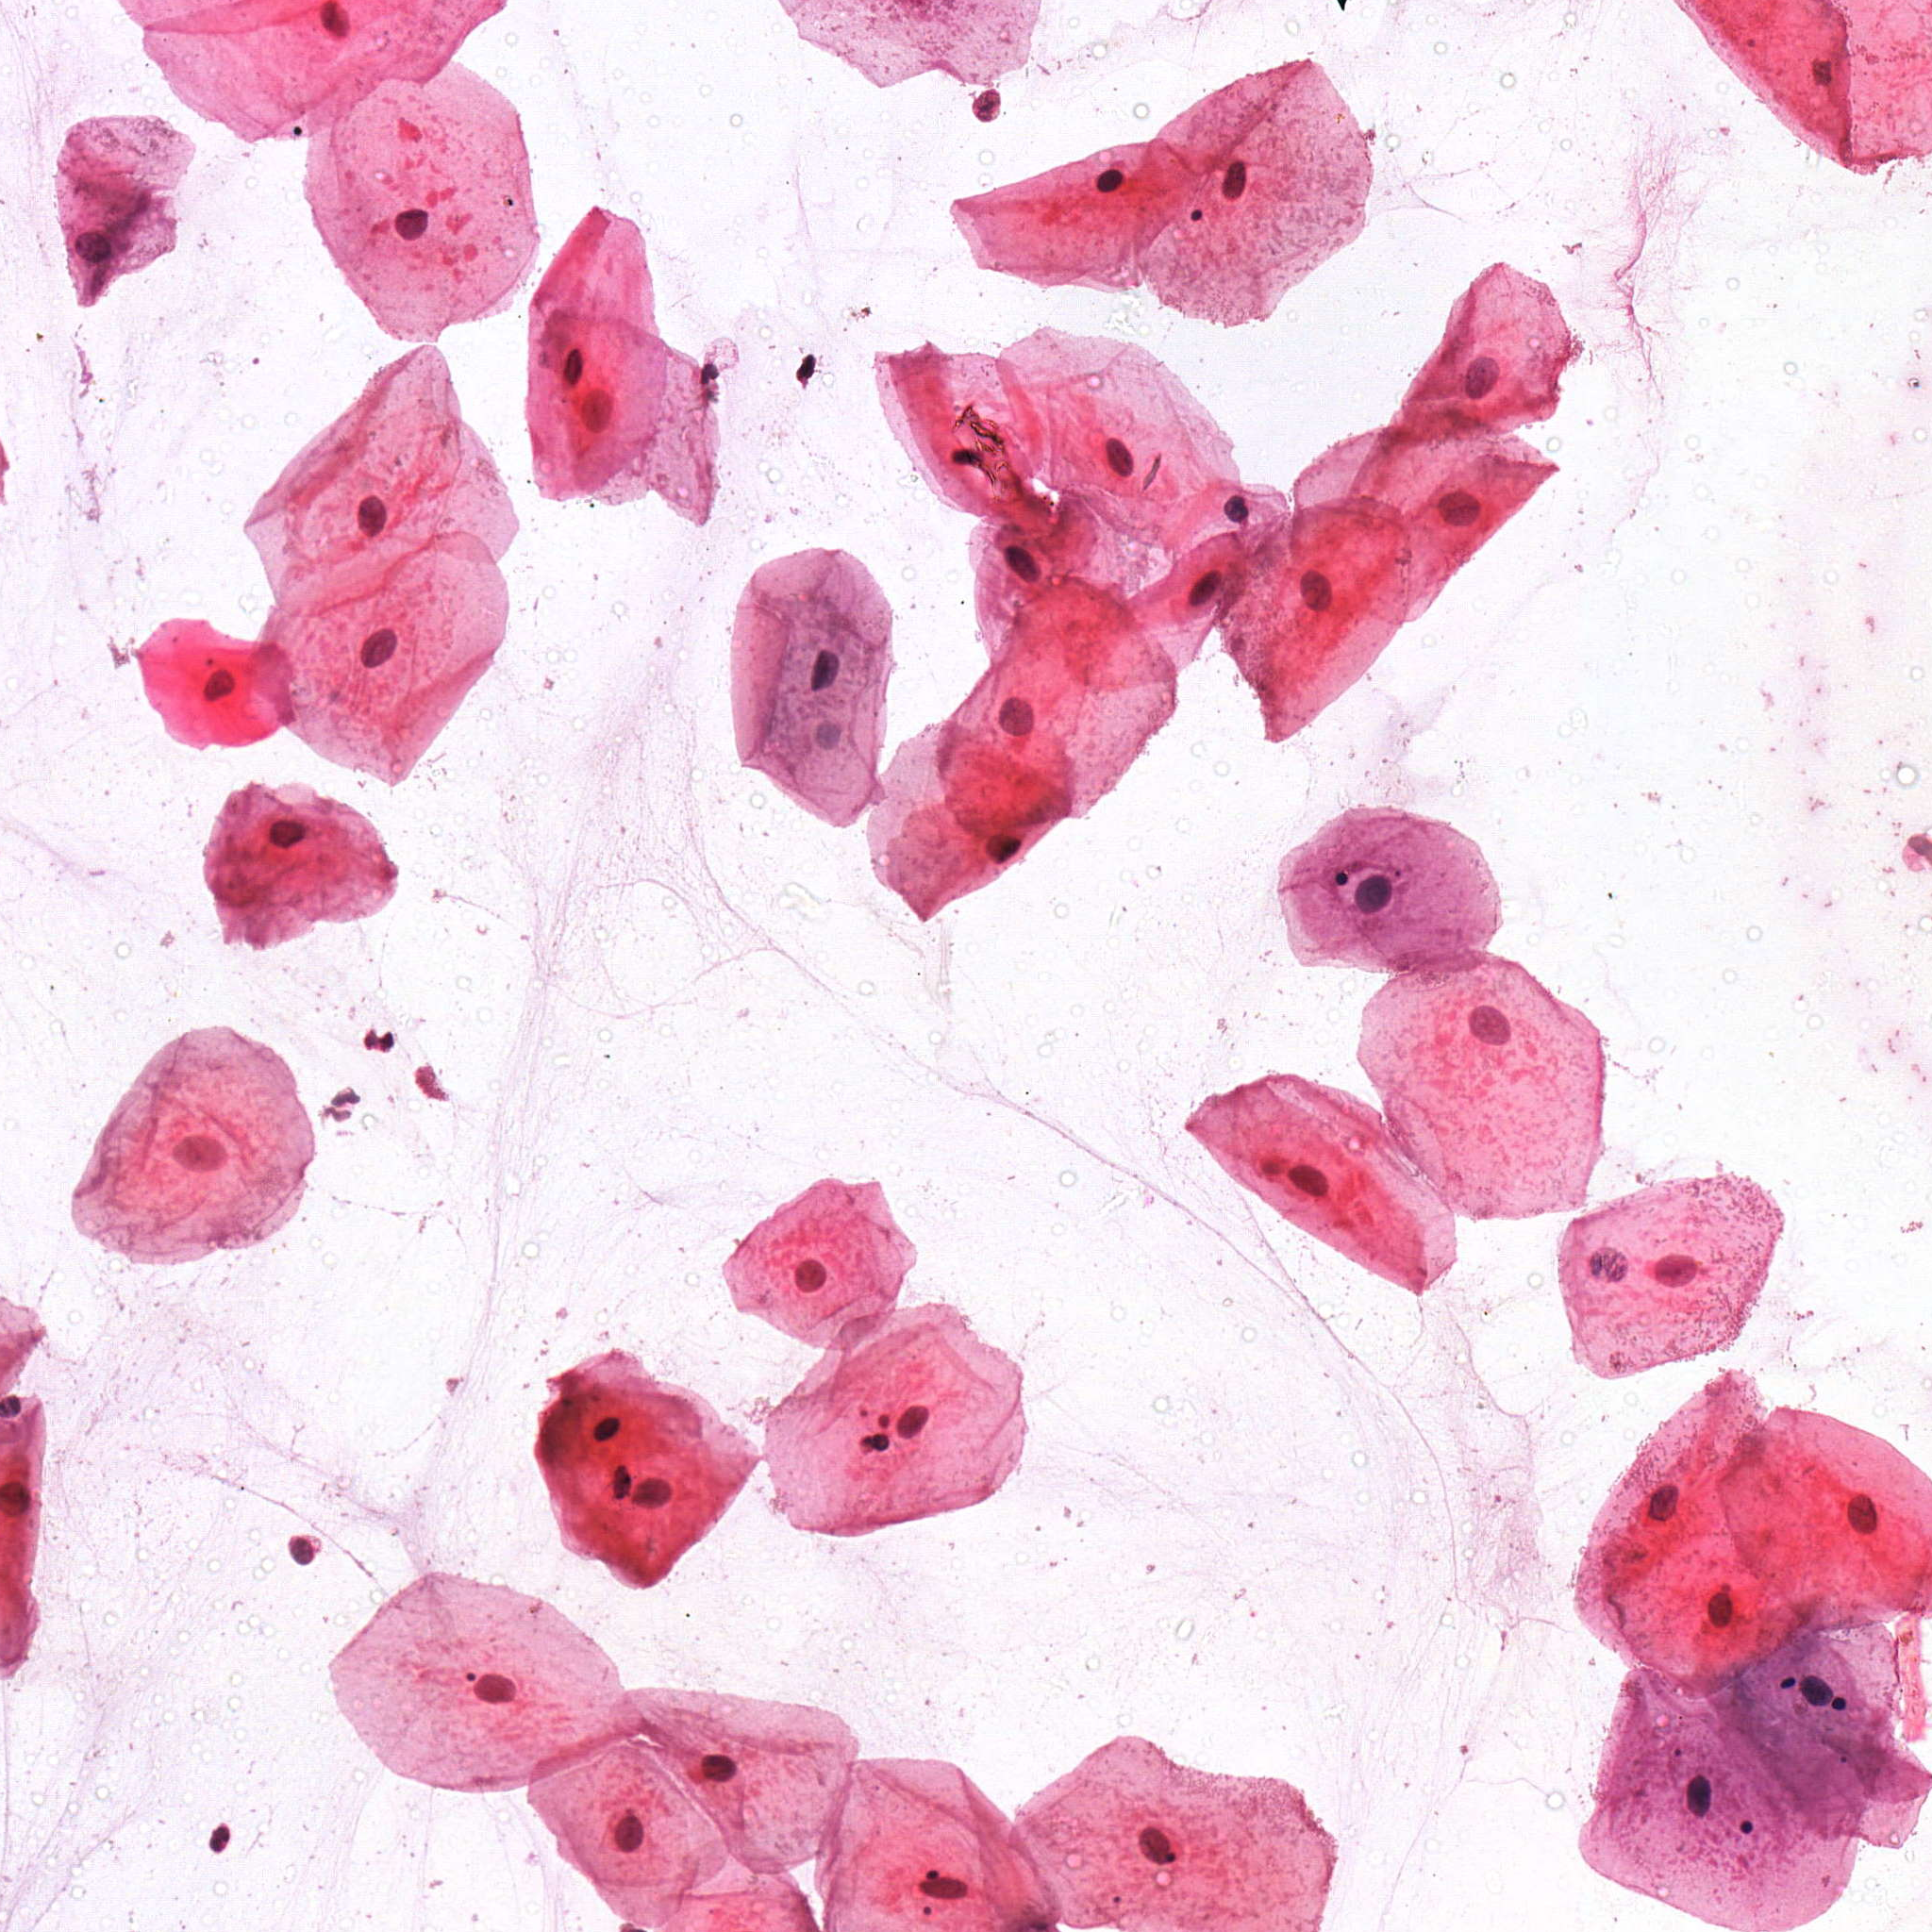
Cells brushed from the oral mucosa, Pap stain.
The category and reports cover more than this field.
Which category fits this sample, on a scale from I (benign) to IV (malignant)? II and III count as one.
Category I: normal or benign squamous epithelial cells, no cytological atypia.
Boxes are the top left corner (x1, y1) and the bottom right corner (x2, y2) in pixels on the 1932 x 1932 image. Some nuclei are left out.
Nuclei: x1=322, y1=1, x2=350, y2=38; x1=1813, y1=61, x2=1833, y2=85; x1=1094, y1=169, x2=1124, y2=192; x1=1220, y1=160, x2=1246, y2=200; x1=394, y1=208, x2=427, y2=240; x1=75, y1=232, x2=112, y2=265; x1=564, y1=350, x2=582, y2=385; x1=1464, y1=354, x2=1503, y2=399; x1=581, y1=389, x2=613, y2=432; x1=954, y1=449, x2=980, y2=463; x1=1103, y1=437, x2=1131, y2=475; x1=1431, y1=486, x2=1480, y2=527; x1=1225, y1=497, x2=1247, y2=522; x1=358, y1=495, x2=386, y2=536; x1=1003, y1=545, x2=1038, y2=580; x1=1187, y1=569, x2=1222, y2=606; x1=1295, y1=570, x2=1330, y2=609; x1=359, y1=628, x2=396, y2=667; x1=809, y1=648, x2=837, y2=691; x1=202, y1=669, x2=235, y2=700; x1=996, y1=697, x2=1033, y2=736; x1=268, y1=819, x2=304, y2=848; x1=987, y1=835, x2=1020, y2=860; x1=1354, y1=874, x2=1391, y2=913; x1=1468, y1=1005, x2=1510, y2=1044; x1=172, y1=1136, x2=227, y2=1170; x1=1286, y1=1163, x2=1328, y2=1196; x1=1655, y1=1253, x2=1700, y2=1287; x1=794, y1=1261, x2=825, y2=1290; x1=897, y1=1407, x2=927, y2=1436; x1=595, y1=1420, x2=619, y2=1441; x1=629, y1=1476, x2=672, y2=1507; x1=1647, y1=1484, x2=1678, y2=1520; x1=1846, y1=1494, x2=1876, y2=1533; x1=1707, y1=1585, x2=1733, y2=1627; x1=474, y1=1674, x2=515, y2=1703; x1=1799, y1=1675, x2=1832, y2=1706; x1=700, y1=1753, x2=736, y2=1782; x1=1686, y1=1774, x2=1710, y2=1816; x1=612, y1=1811, x2=643, y2=1851; x1=1139, y1=1826, x2=1176, y2=1863; x1=919, y1=1870, x2=966, y2=1899
Original report on the patient: Normal.
Later read of this slide: NILM.